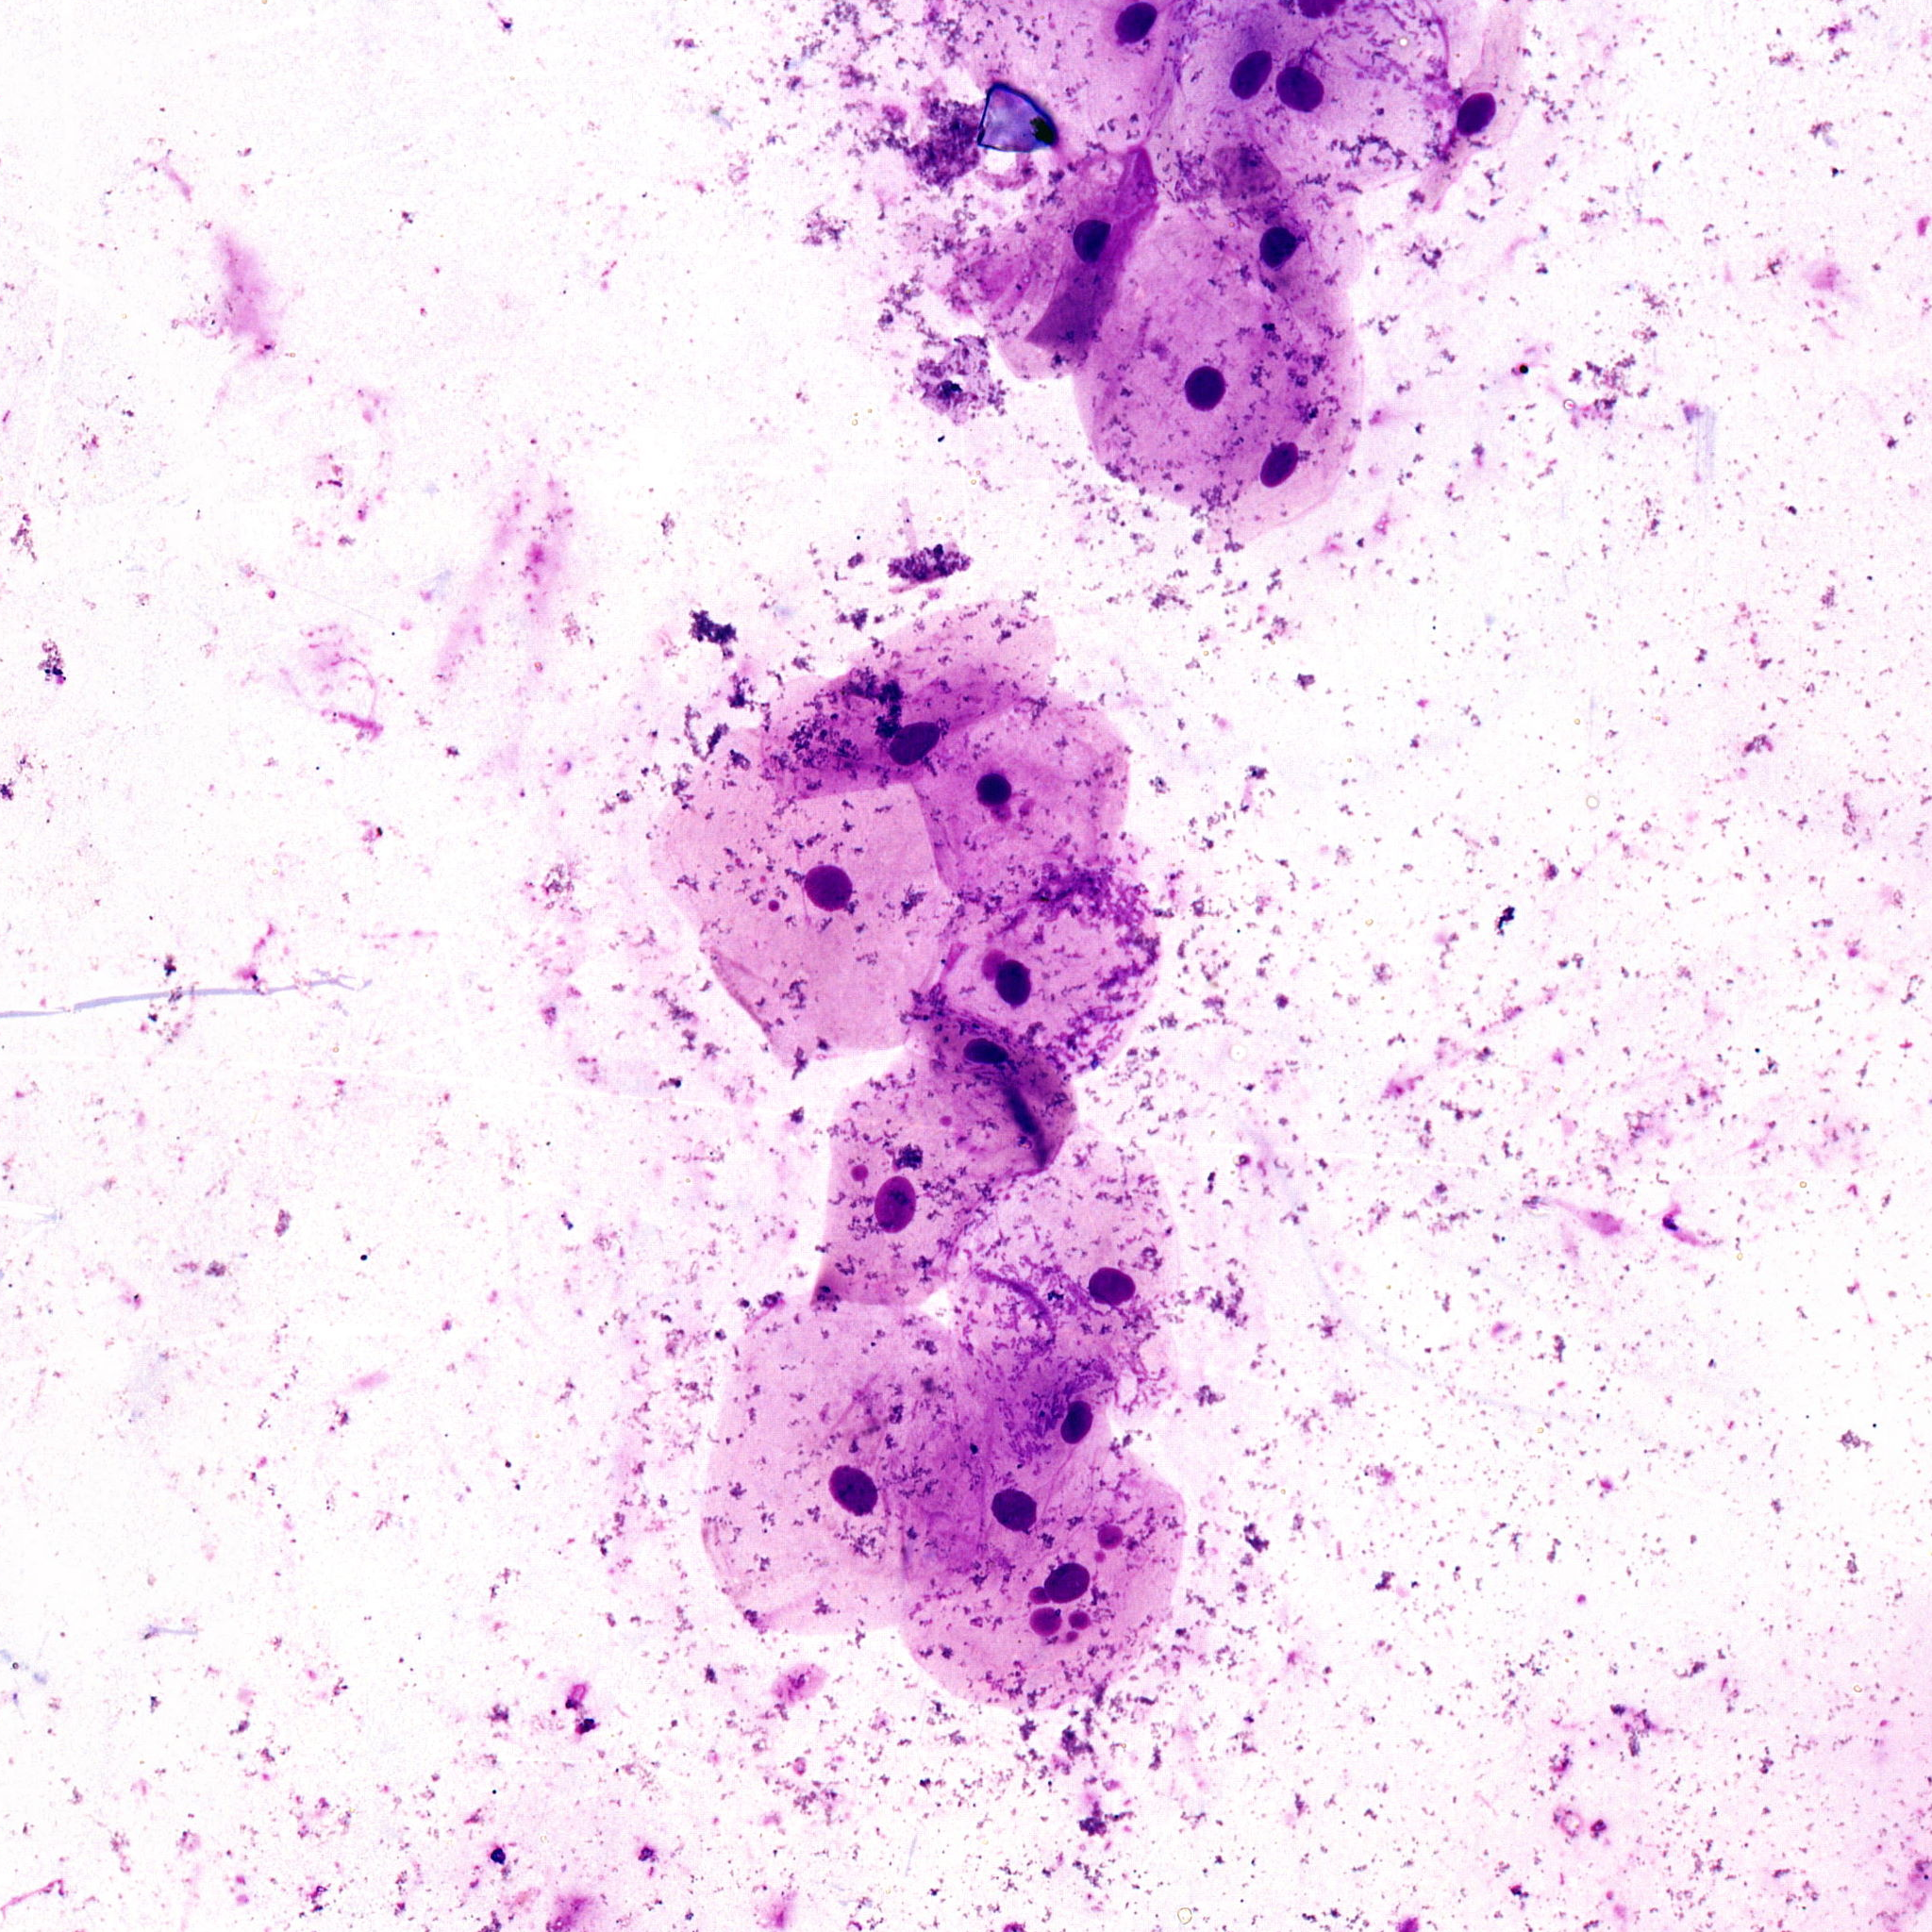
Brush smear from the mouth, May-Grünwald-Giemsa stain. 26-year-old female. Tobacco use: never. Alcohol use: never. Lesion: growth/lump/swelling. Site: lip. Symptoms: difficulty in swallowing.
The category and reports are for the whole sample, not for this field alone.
Cytological category of the sample: I of IV, benign squamous cells without atypia.
Original report on the patient: Mucous extravasation cyst.
Later read of this slide: Normal.
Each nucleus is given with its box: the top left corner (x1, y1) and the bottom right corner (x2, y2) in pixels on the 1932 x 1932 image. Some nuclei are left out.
Nuclei: x1=1115, y1=0, x2=1157, y2=46; x1=1230, y1=50, x2=1273, y2=99; x1=1274, y1=67, x2=1324, y2=112; x1=1457, y1=92, x2=1494, y2=136; x1=1074, y1=221, x2=1109, y2=261; x1=1259, y1=228, x2=1304, y2=270; x1=1185, y1=366, x2=1225, y2=411; x1=1261, y1=441, x2=1300, y2=488; x1=890, y1=723, x2=939, y2=765; x1=975, y1=773, x2=1012, y2=805; x1=804, y1=863, x2=852, y2=912; x1=994, y1=959, x2=1030, y2=1006; x1=964, y1=1039, x2=1008, y2=1063; x1=874, y1=1175, x2=916, y2=1233; x1=1088, y1=1266, x2=1137, y2=1306; x1=1060, y1=1400, x2=1092, y2=1444; x1=829, y1=1466, x2=876, y2=1517; x1=991, y1=1488, x2=1037, y2=1532; x1=1045, y1=1562, x2=1090, y2=1605